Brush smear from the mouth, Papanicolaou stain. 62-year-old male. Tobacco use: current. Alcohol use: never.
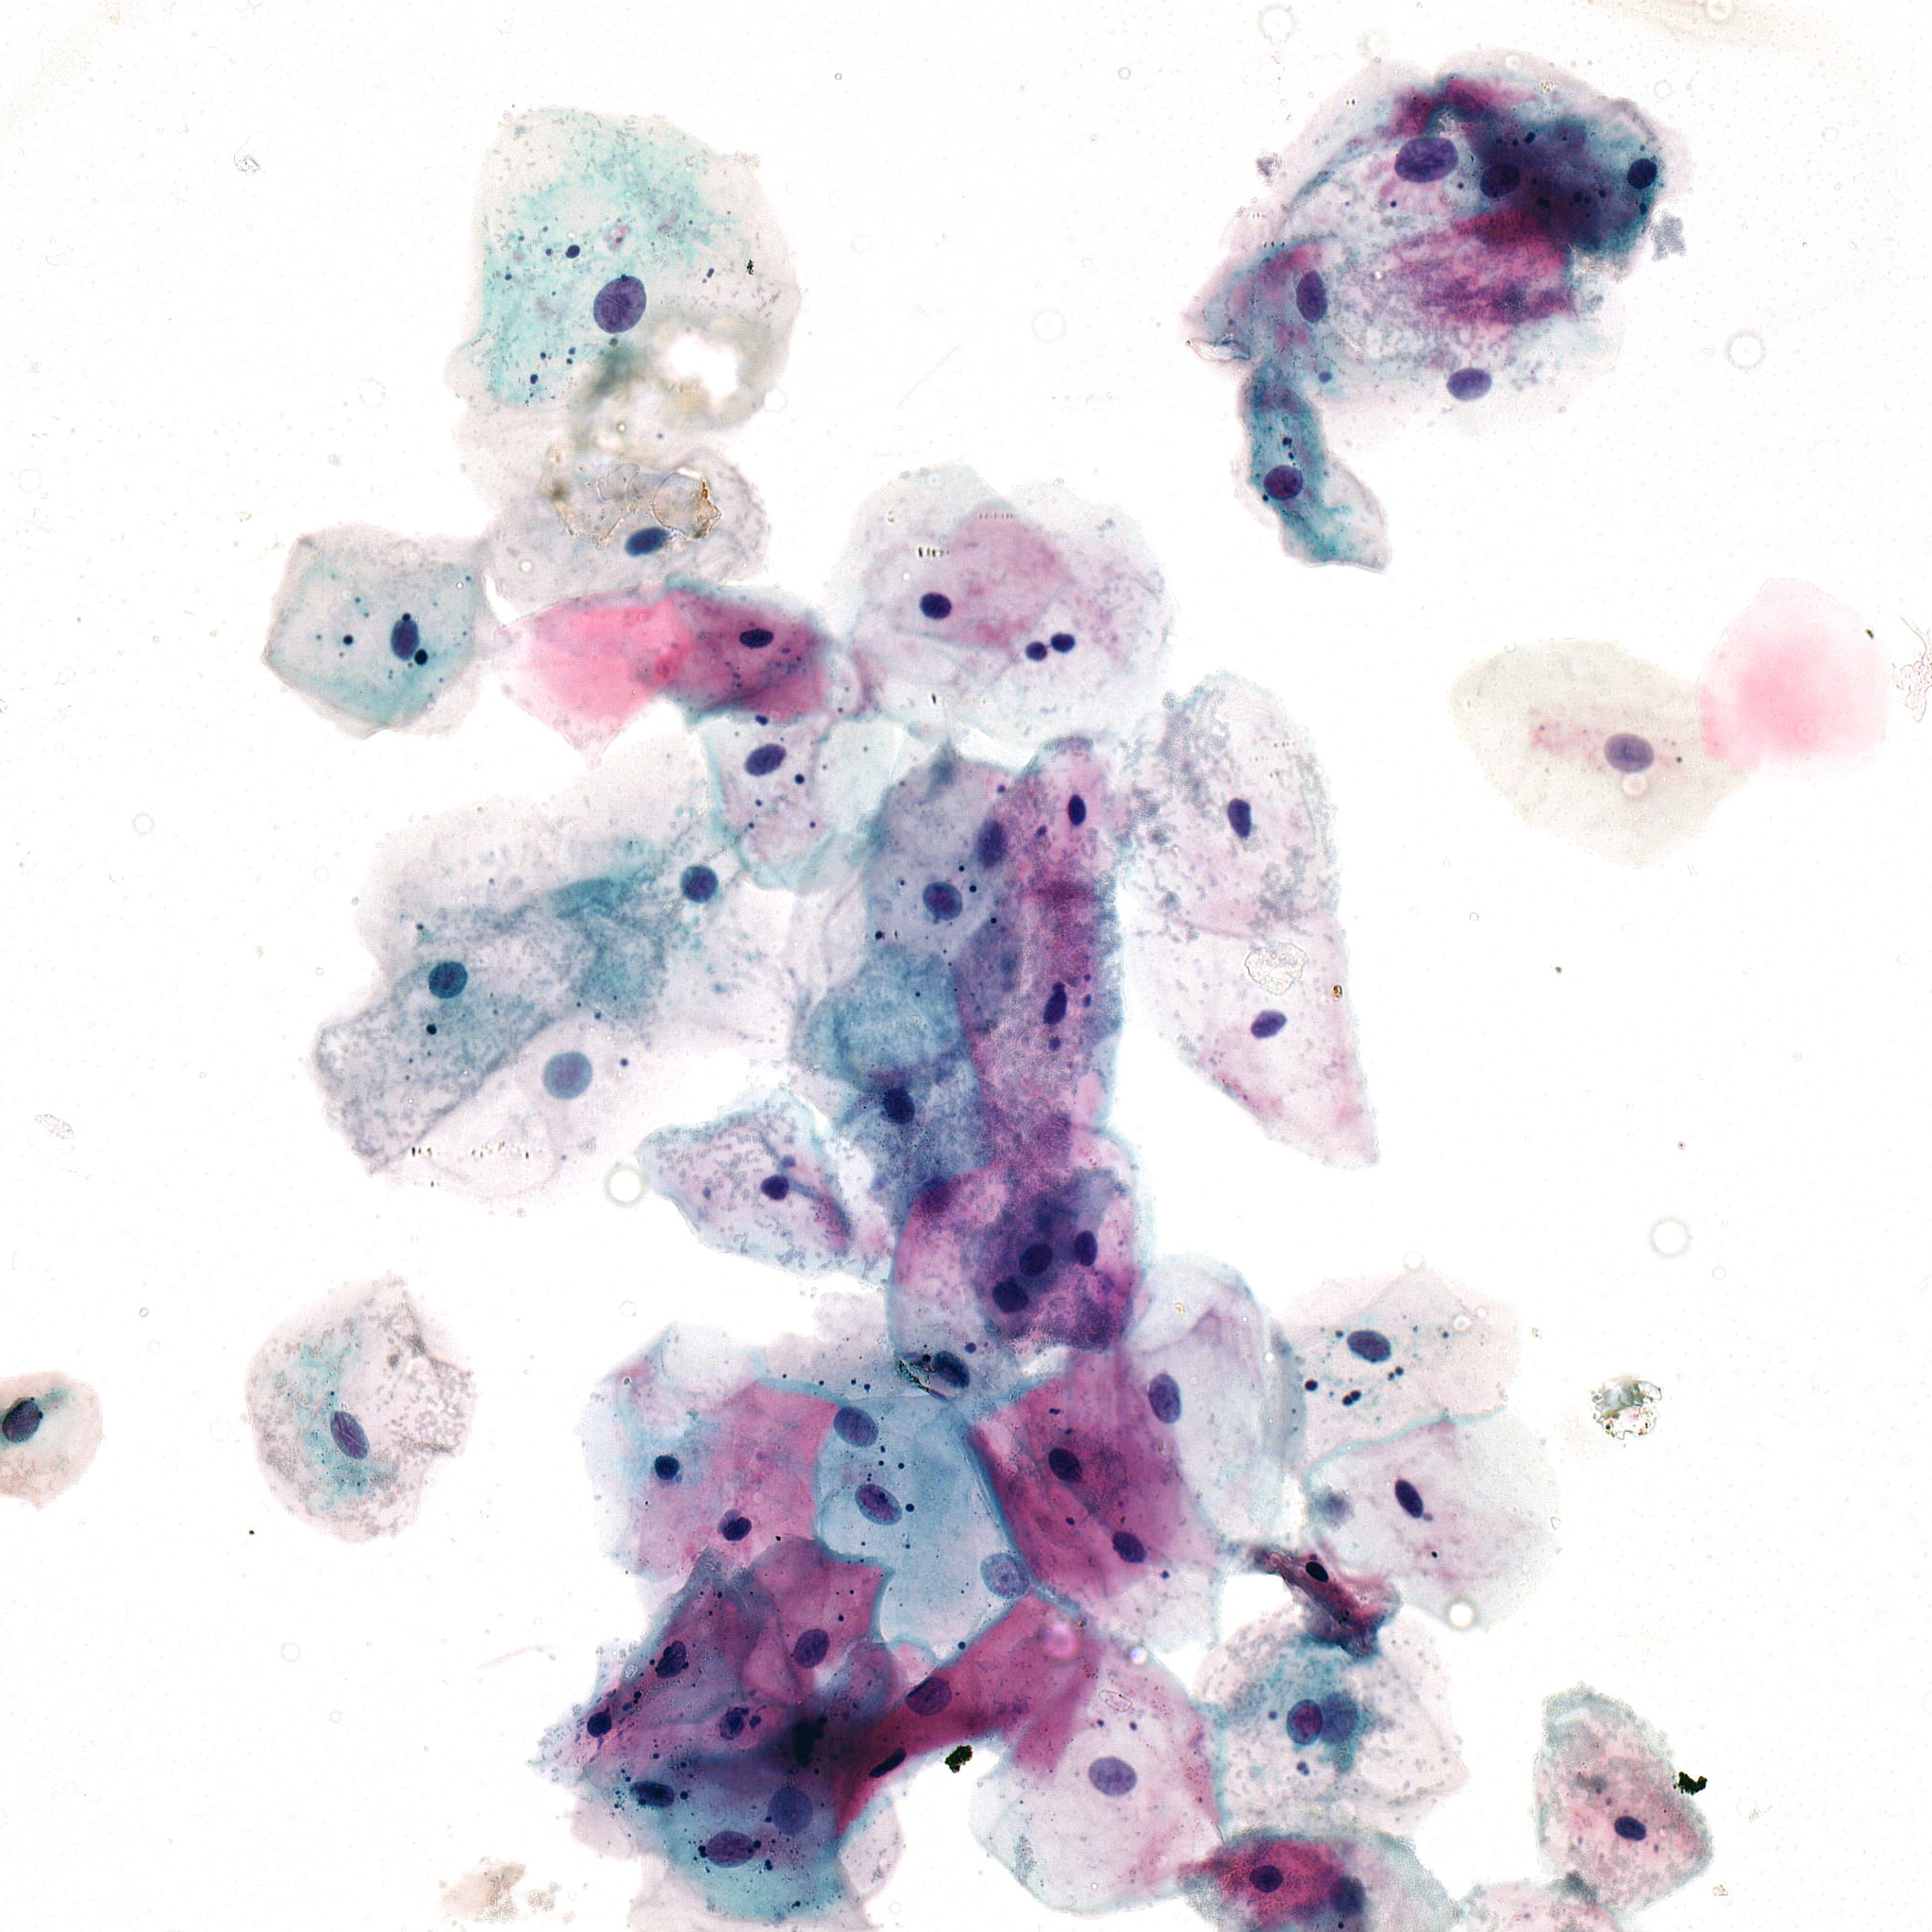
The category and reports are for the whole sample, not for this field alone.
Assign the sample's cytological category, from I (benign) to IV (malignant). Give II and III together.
Category I: normal or benign squamous epithelial cells, no cytological atypia.
Patient's initial cytology report: Normal.
Review of this slide: NILM.
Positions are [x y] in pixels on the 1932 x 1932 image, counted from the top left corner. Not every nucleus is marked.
Nuclei: [1426 159]; [1642 173]; [1500 181]; [1311 298]; [619 303]; [1469 384]; [1282 482]; [646 541]; [935 605]; [756 637]; [404 639]; [1629 752]; [765 759]; [1076 809]; [1241 818]; [990 841]; [699 883]; [942 902]; [448 979]; [1055 1003]; [1268 1024]; [567 1074]; [898 1105]; [774 1187]; [934 1194]; [1085 1248]; [1036 1260]; [1010 1294]; [1368 1345]; [951 1370]; [1164 1398]; [21 1422]; [855 1426]; [350 1434]; [1066 1465]; [667 1466]; [1409 1498]; [878 1503]; [736 1528]; [1129 1546]; [809 1648]; [671 1660]; [928 1695]; [1337 1713]; [1303 1722]; [599 1724]; [731 1725]; [1112 1775]; [651 1793]; [791 1810]; [1629 1828]; [732 1849]; [1266 1878]; [1349 1894]